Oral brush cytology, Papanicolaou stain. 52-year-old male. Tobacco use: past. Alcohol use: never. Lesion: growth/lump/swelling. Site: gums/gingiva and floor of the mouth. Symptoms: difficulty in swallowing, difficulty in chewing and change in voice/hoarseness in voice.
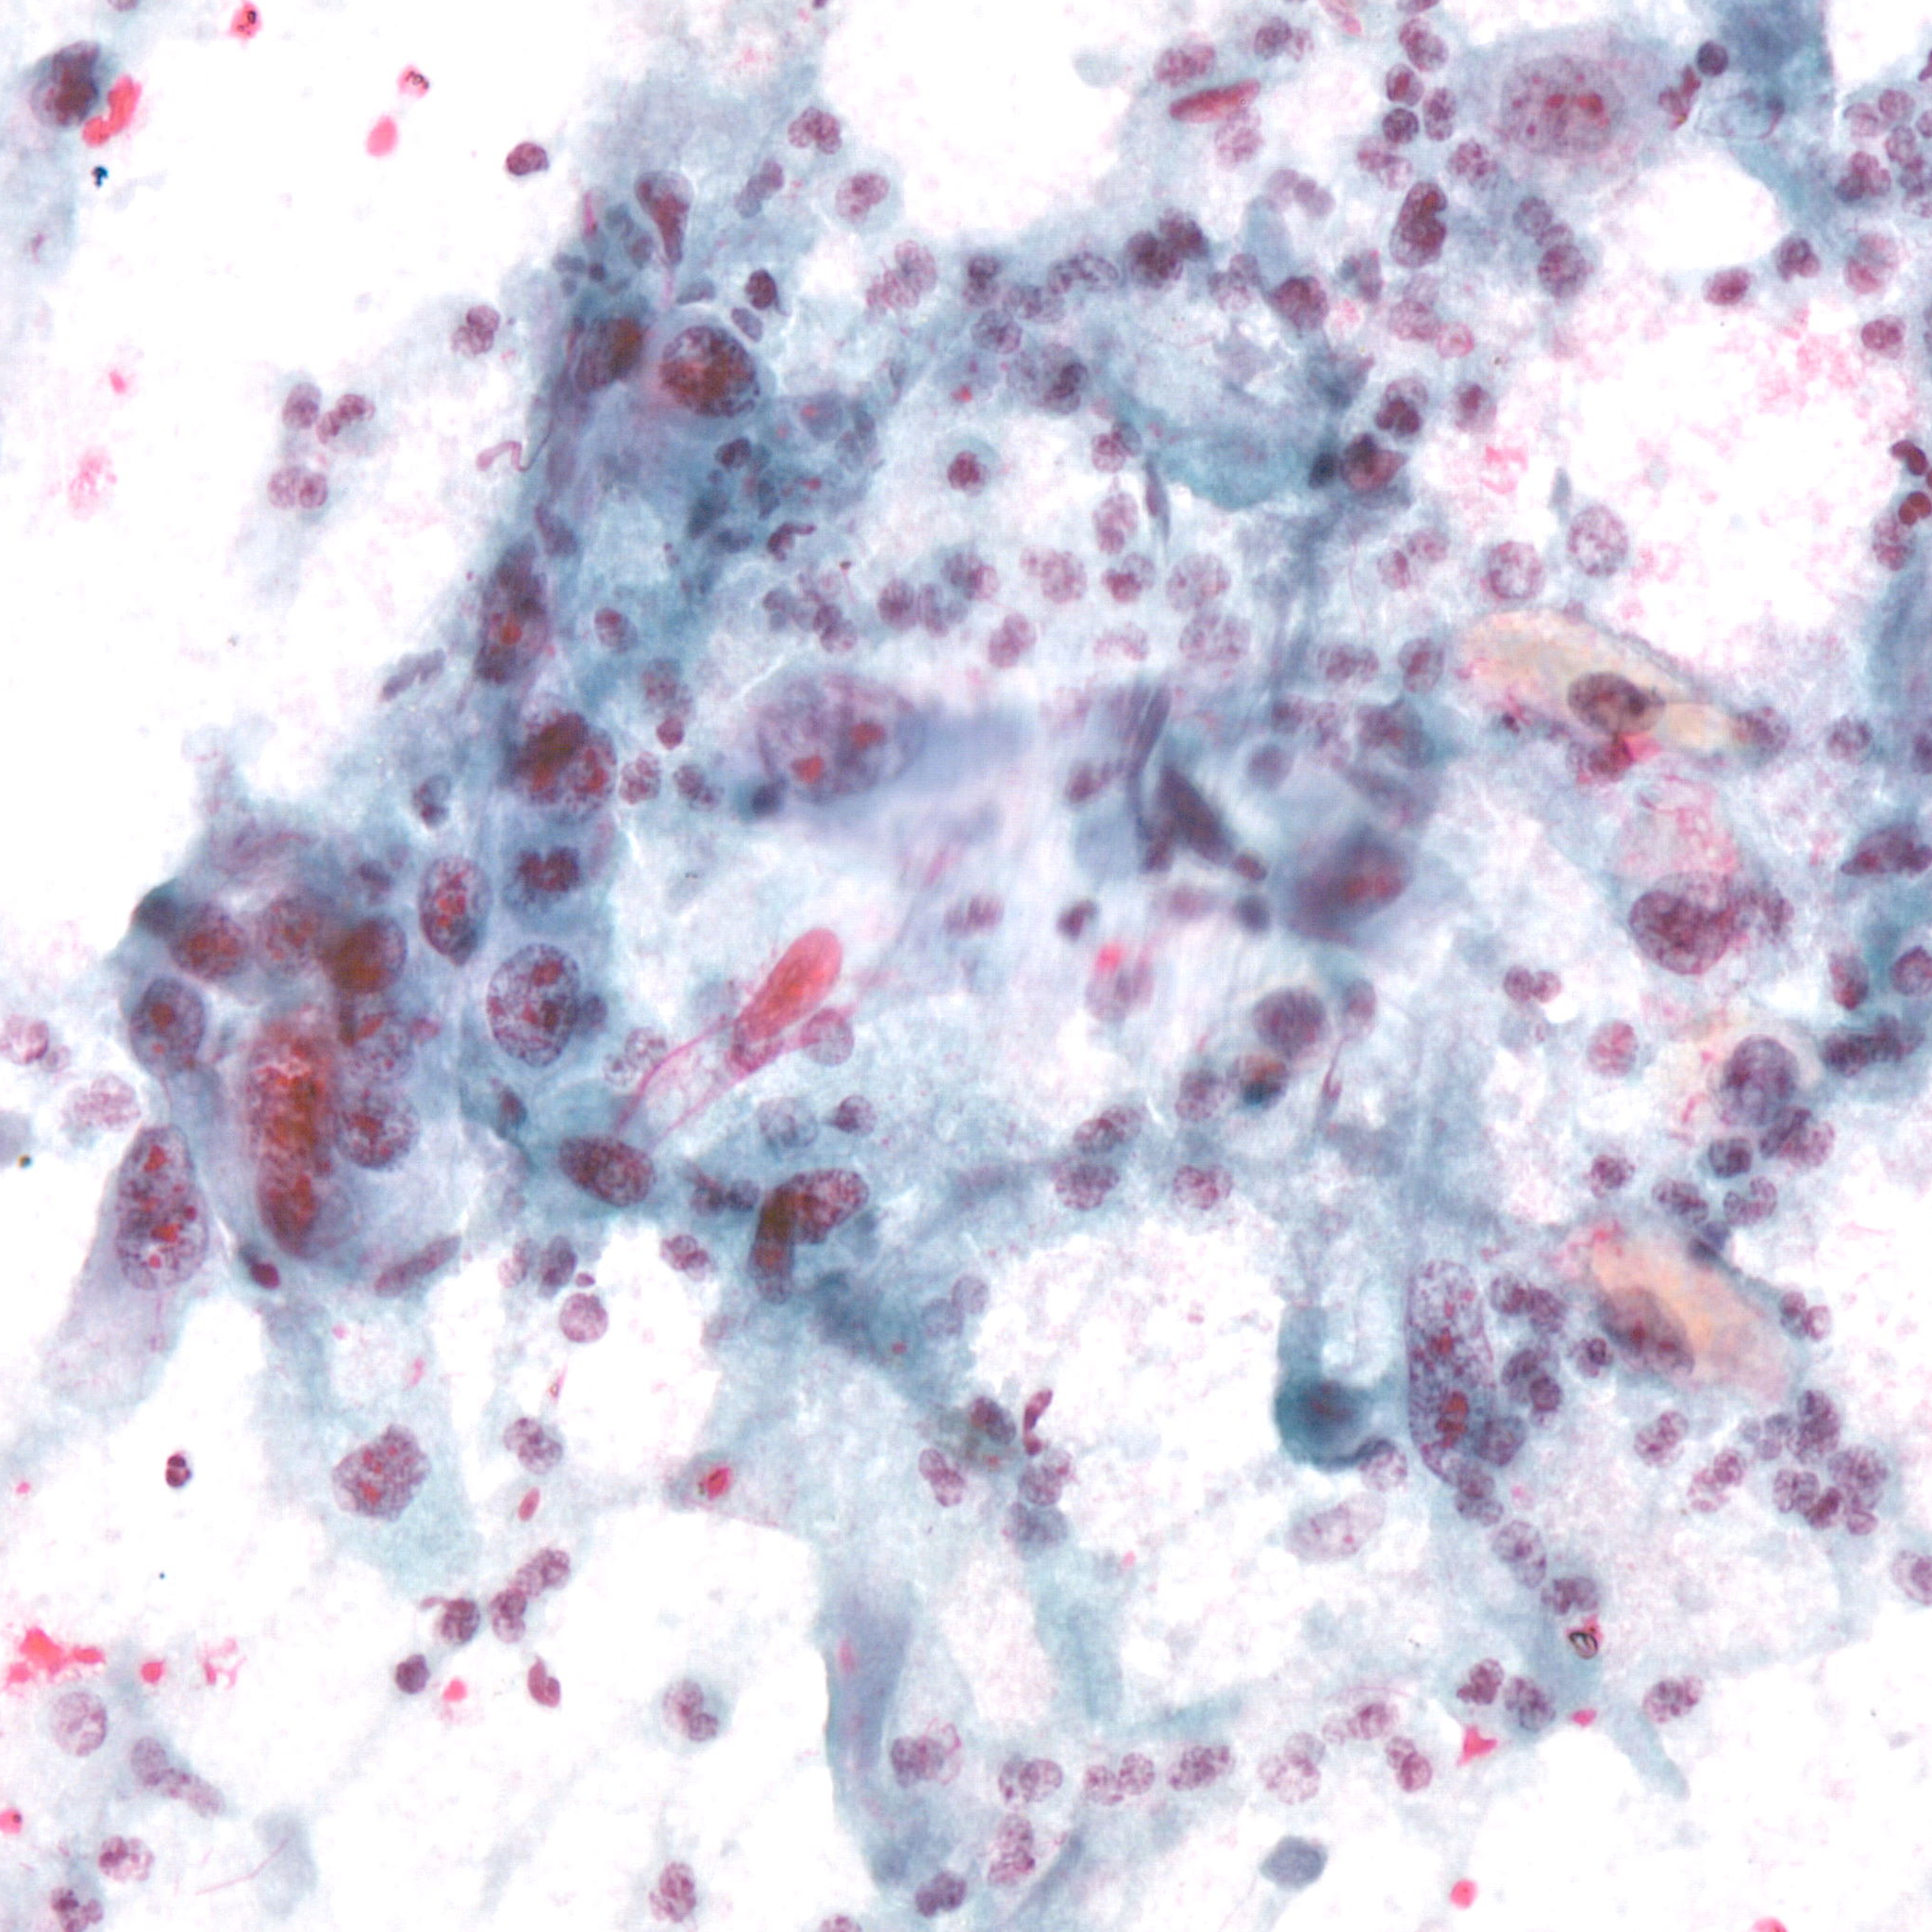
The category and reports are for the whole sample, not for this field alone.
The sample was graded category IV on a scale from I to IV: malignant cells with marked atypia.
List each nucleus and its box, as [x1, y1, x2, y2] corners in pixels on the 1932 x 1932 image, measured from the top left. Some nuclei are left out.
Nuclei: [1495, 61, 1619, 157]; [577, 315, 645, 394]; [660, 327, 755, 414]; [474, 537, 544, 691]; [1568, 673, 1662, 731]; [762, 665, 929, 803]; [544, 728, 614, 820]; [419, 855, 488, 968]; [260, 890, 330, 977]; [1633, 893, 1733, 975]; [173, 903, 256, 986]; [325, 921, 407, 995]; [489, 945, 579, 1066]; [128, 976, 201, 1075]; [1713, 1036, 1804, 1125]; [331, 1086, 415, 1168]; [561, 1141, 657, 1204]; [112, 1127, 204, 1288]; [753, 1168, 869, 1300]; [1412, 1263, 1499, 1480]; [332, 1428, 431, 1520]
First report, for the patient: Squamous cell carcinoma.
Second report, for this slide: Cell scant, binucleation, crumpled chromatin visible; SCC.